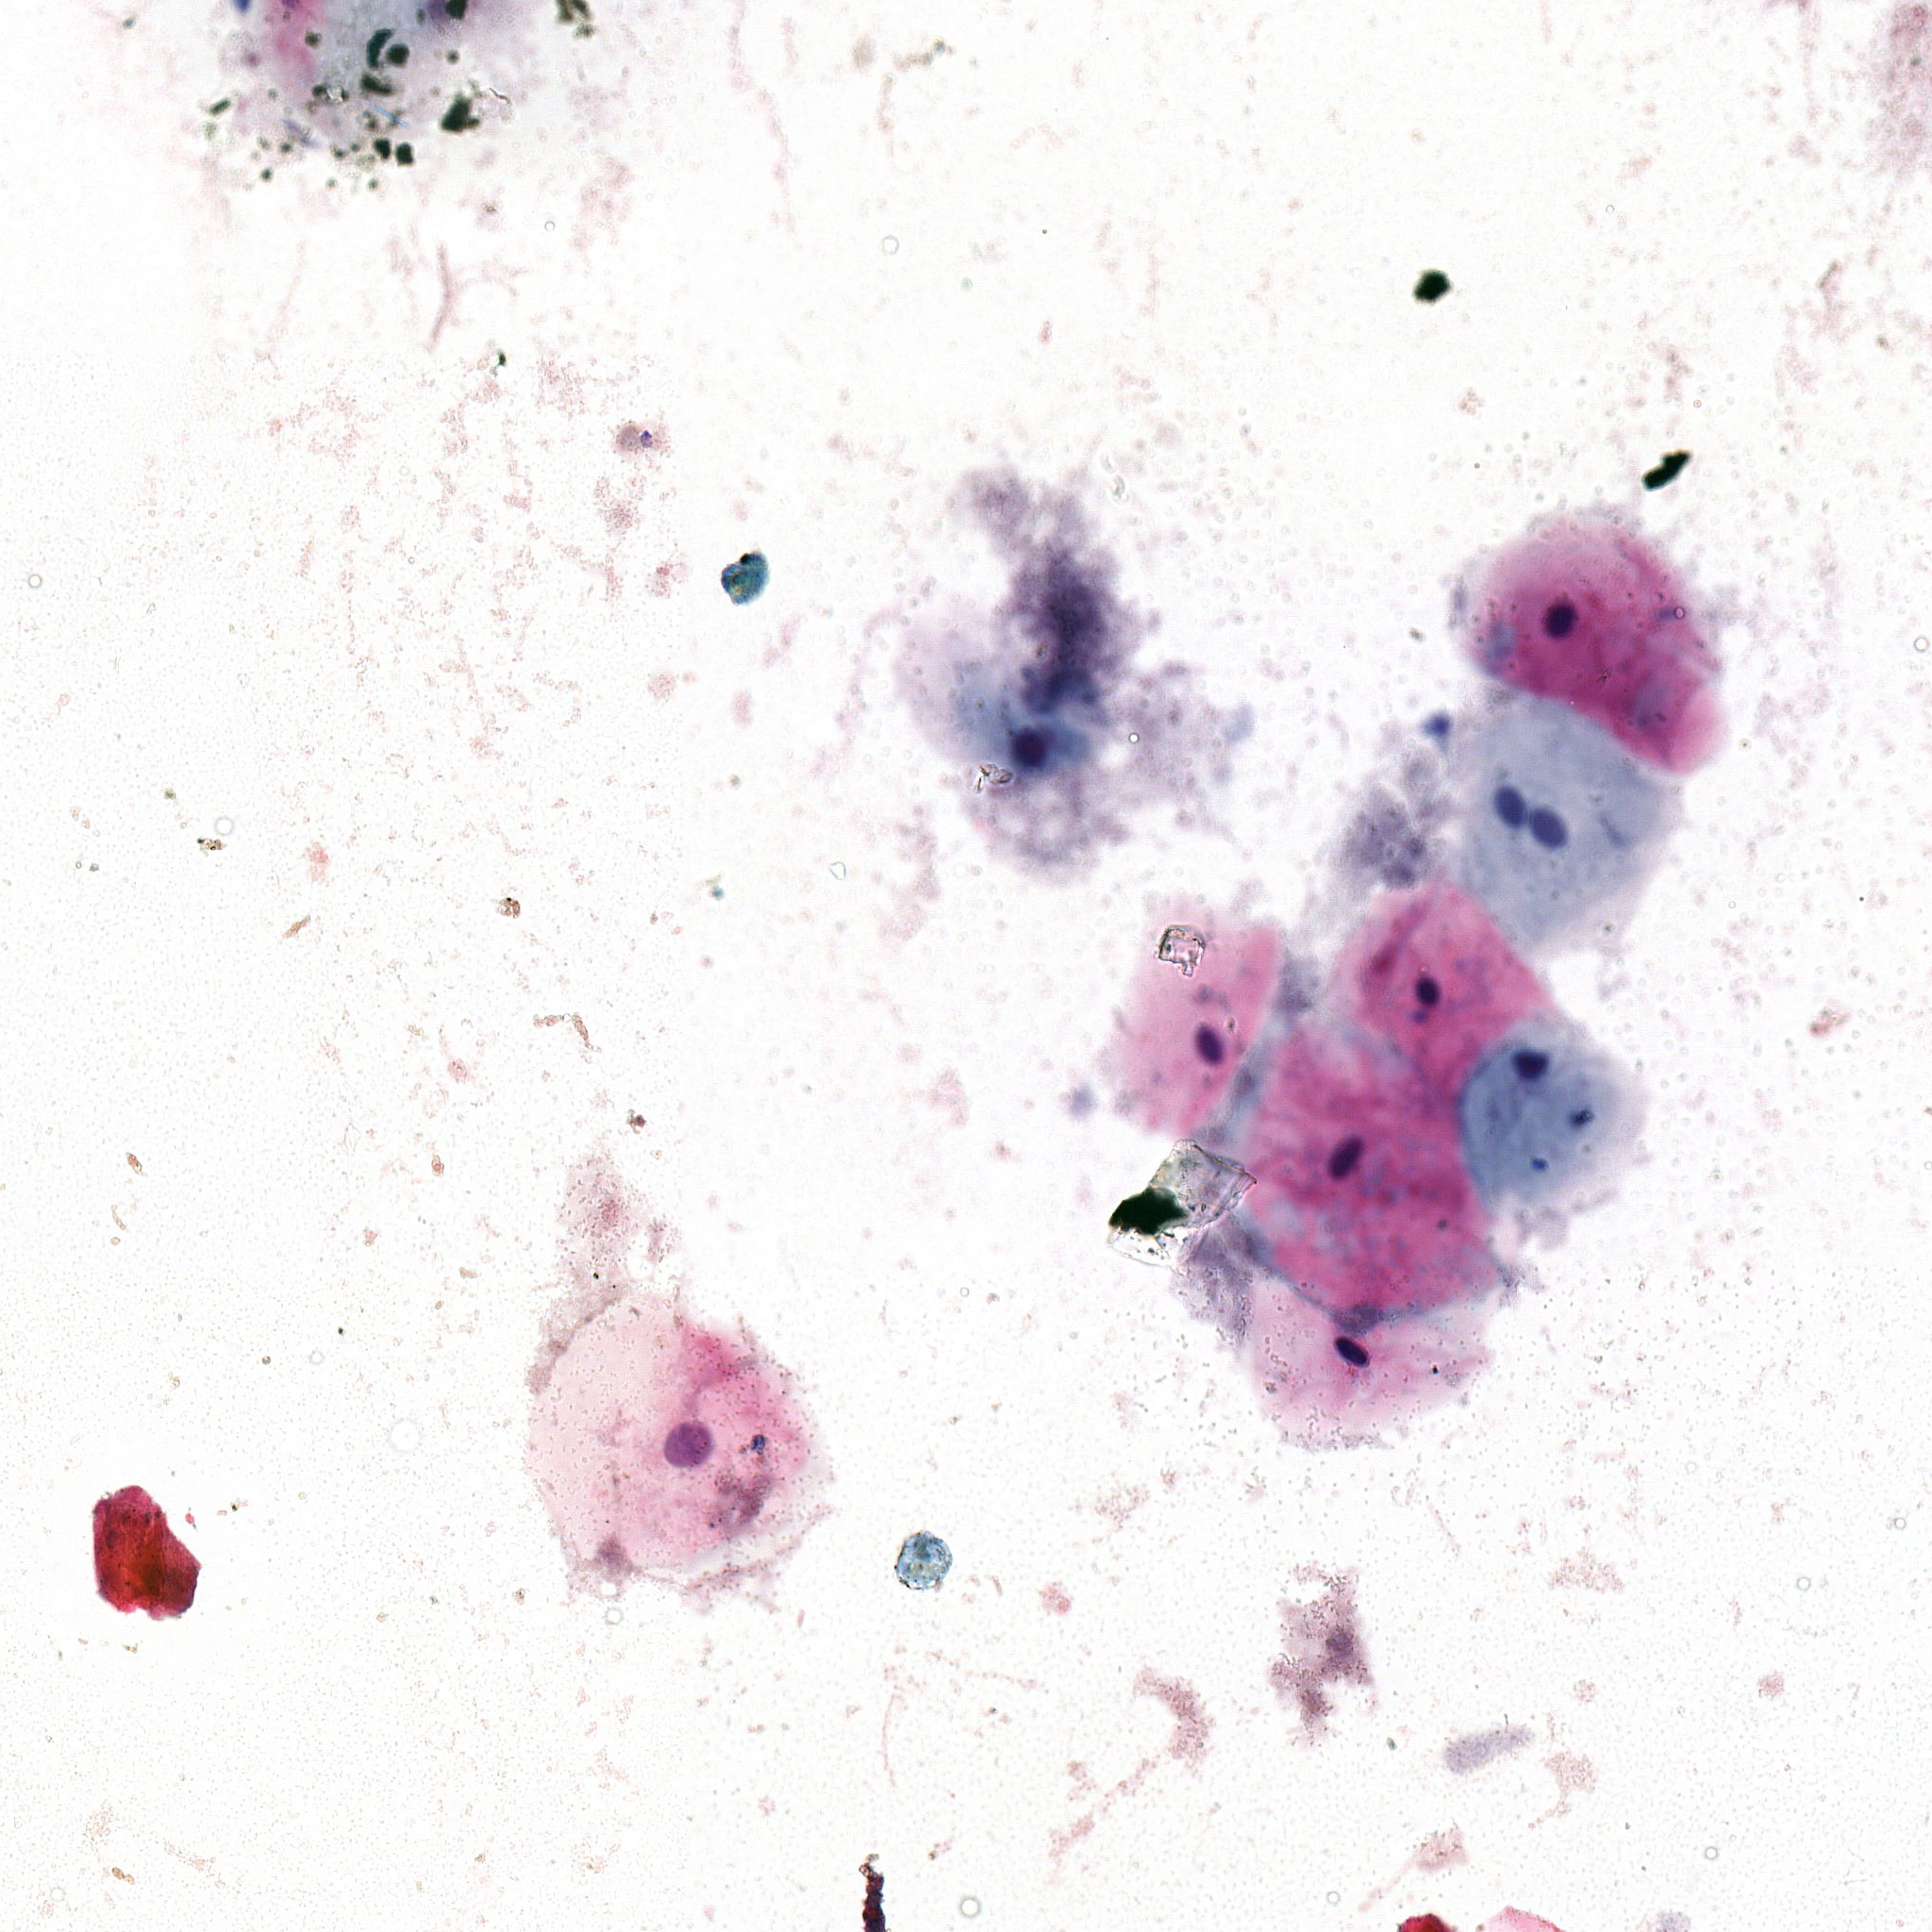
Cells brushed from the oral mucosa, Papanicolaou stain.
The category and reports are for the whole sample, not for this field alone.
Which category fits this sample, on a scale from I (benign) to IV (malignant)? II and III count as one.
Category II or III: mild changes up to atypical or suspicious cells, not definitely malignant.
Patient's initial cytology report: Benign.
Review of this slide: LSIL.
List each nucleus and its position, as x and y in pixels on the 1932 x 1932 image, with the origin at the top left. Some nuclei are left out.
Nuclei: x=1559, y=620; x=1028, y=749; x=1510, y=809; x=1549, y=827; x=1428, y=992; x=1209, y=1042; x=1532, y=1065; x=1346, y=1157; x=1352, y=1350; x=690, y=1446